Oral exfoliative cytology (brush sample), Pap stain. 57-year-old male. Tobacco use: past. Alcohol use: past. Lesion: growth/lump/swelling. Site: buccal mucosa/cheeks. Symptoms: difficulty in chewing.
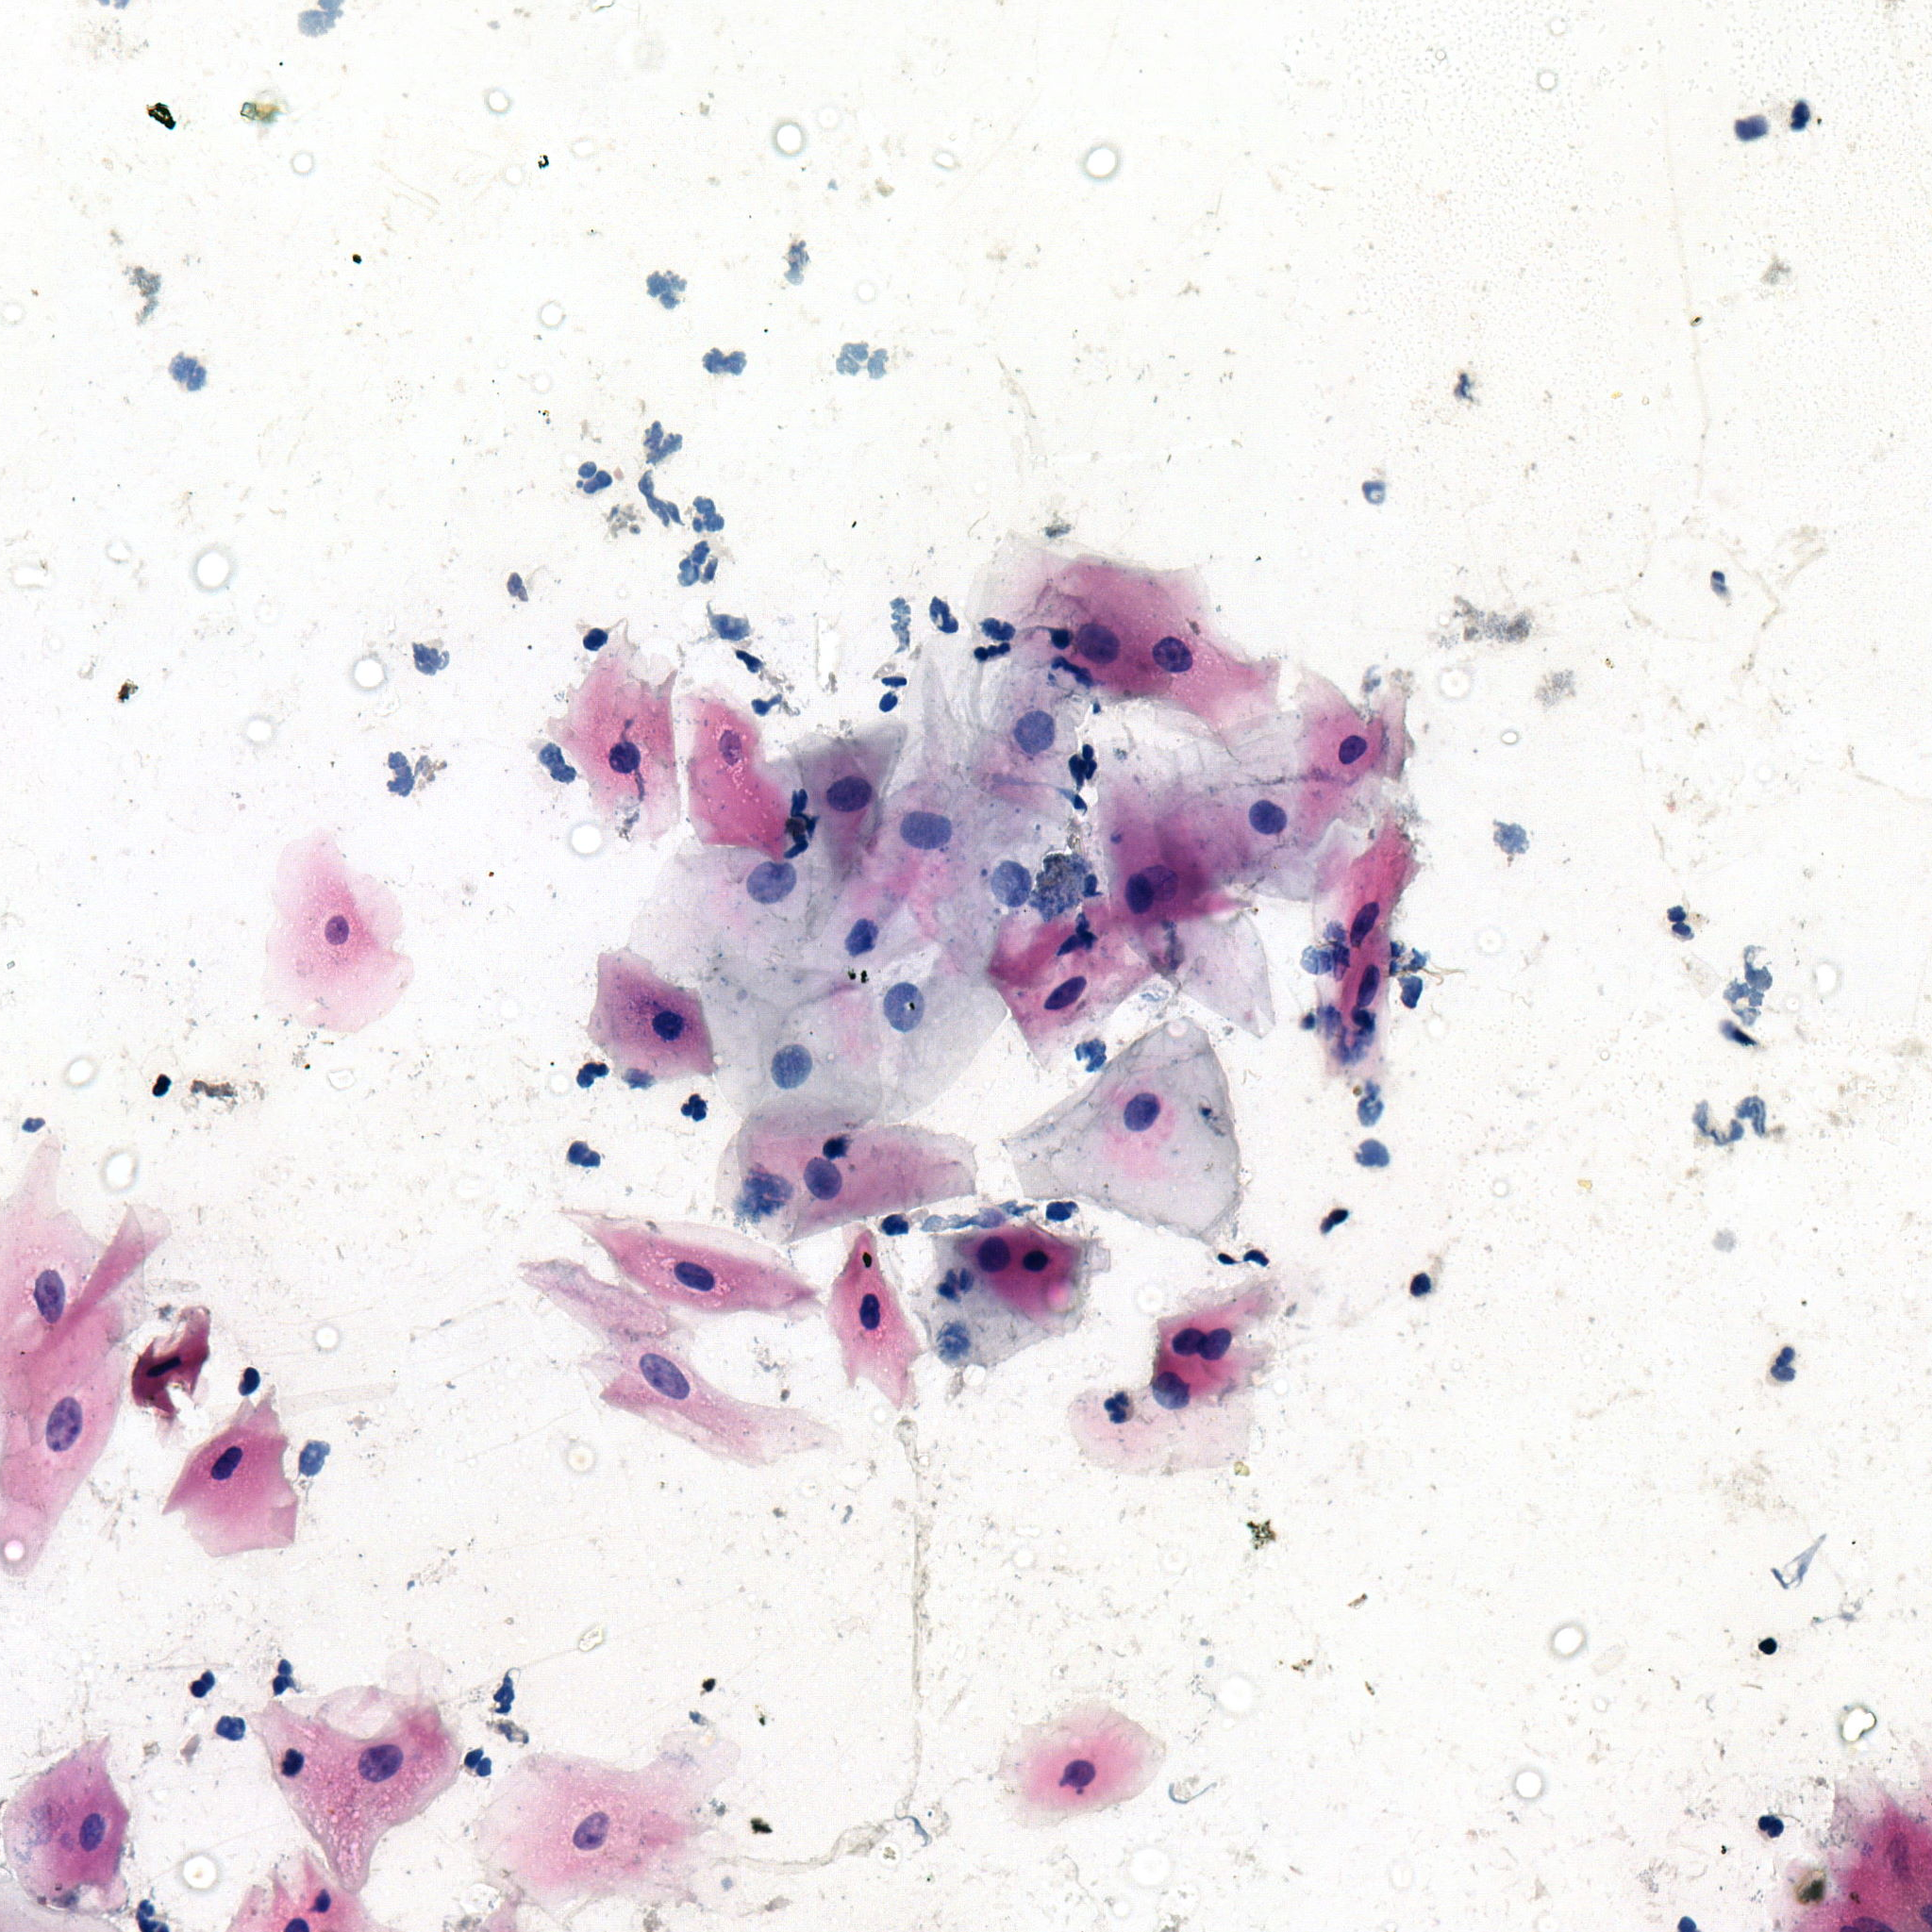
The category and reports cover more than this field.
The sample was graded category II or III on a scale from I to IV: changes from mild to suspicious, short of a definite malignant diagnosis.
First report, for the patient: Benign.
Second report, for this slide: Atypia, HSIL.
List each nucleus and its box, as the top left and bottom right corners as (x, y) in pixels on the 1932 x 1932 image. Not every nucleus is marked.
Nuclei: (1071, 622), (1120, 663); (1152, 636), (1192, 672); (1012, 710), (1054, 754); (720, 732), (740, 765); (1339, 735), (1368, 763); (608, 740), (640, 773); (826, 775), (872, 811); (1249, 799), (1287, 834); (899, 810), (951, 849); (1143, 864), (1177, 901); (747, 864), (795, 902); (991, 860), (1033, 907); (1124, 873), (1154, 913); (1351, 903), (1379, 946); (325, 915), (349, 944); (844, 918), (877, 956); (1356, 964), (1379, 1009); (1043, 976), (1085, 1009); (883, 982), (924, 1032); (652, 1010), (684, 1041); (771, 1044), (811, 1088); (1123, 1091), (1160, 1131); (803, 1157), (841, 1199); (976, 1236), (1011, 1272); (674, 1261), (714, 1291); (33, 1269), (65, 1323); (858, 1293), (879, 1329); (1172, 1327), (1205, 1355); (1203, 1328), (1231, 1360); (640, 1353), (689, 1399); (1152, 1373), (1190, 1410); (45, 1397), (82, 1451); (209, 1446), (241, 1479); (358, 1744), (403, 1781); (1061, 1760), (1095, 1788); (574, 1812), (609, 1849); (78, 1813), (106, 1851); (286, 1918), (308, 1932)